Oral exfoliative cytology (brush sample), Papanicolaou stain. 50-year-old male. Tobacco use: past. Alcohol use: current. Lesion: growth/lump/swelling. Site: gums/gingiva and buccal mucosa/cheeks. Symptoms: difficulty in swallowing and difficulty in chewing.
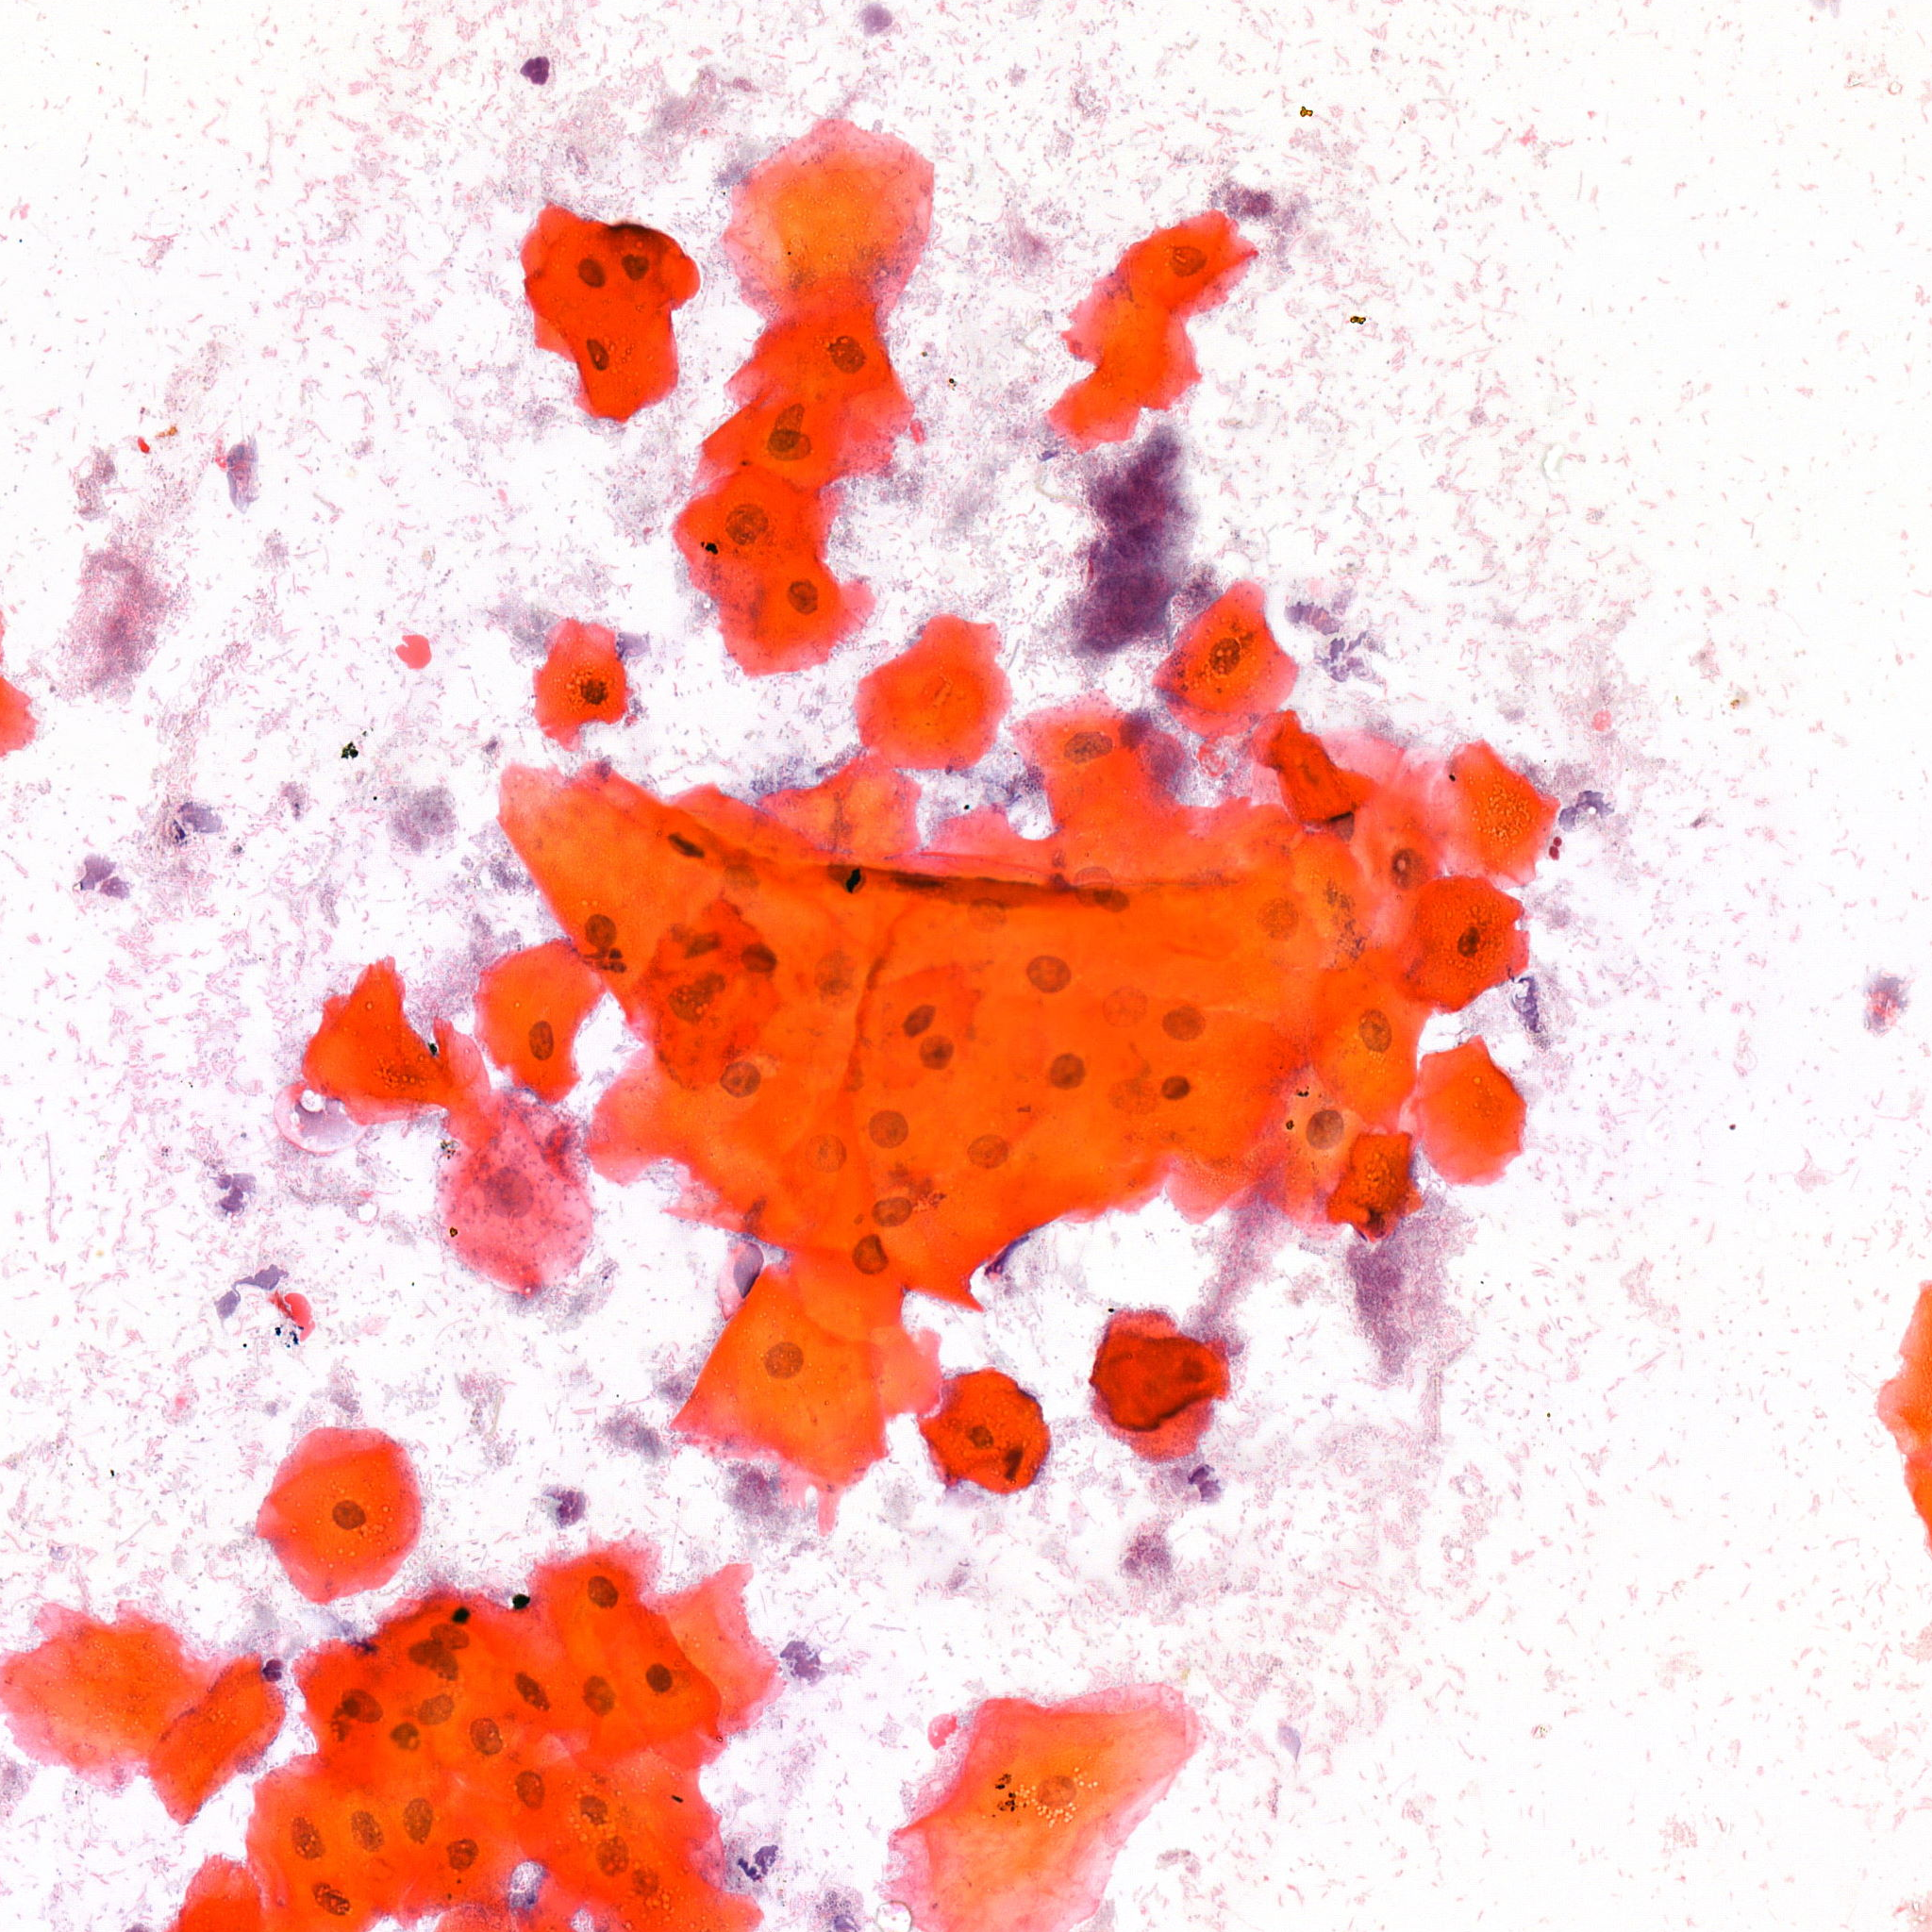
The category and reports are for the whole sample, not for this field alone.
The sample was graded category I on a scale from I to IV: benign squamous cells without atypia.
Patient's initial cytology report: Focal dense lymphocytic infiltrate with fibrosis.
Review of this slide: Normal, uneven smear.
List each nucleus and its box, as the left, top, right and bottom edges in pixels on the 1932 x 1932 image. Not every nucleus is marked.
Nuclei: left=577, top=258, right=607, bottom=289; left=829, top=334, right=865, bottom=372; left=587, top=338, right=608, bottom=369; left=771, top=403, right=806, bottom=452; left=725, top=503, right=769, bottom=543; left=786, top=579, right=820, bottom=616; left=1208, top=636, right=1240, bottom=672; left=579, top=678, right=610, bottom=705; left=1064, top=732, right=1113, bottom=763; left=1391, top=848, right=1430, bottom=890; left=1073, top=866, right=1115, bottom=906; left=1103, top=891, right=1128, bottom=911; left=967, top=899, right=1006, bottom=932; left=1259, top=900, right=1298, bottom=939; left=584, top=914, right=618, bottom=951; left=684, top=934, right=723, bottom=956; left=743, top=942, right=779, bottom=973; left=1026, top=955, right=1071, bottom=993; left=821, top=977, right=858, bottom=1011; left=669, top=987, right=702, bottom=1024; left=1104, top=990, right=1146, bottom=1024; left=904, top=1006, right=935, bottom=1034; left=1161, top=1007, right=1206, bottom=1041; left=1357, top=1010, right=1391, bottom=1053; left=529, top=1019, right=553, bottom=1060; left=919, top=1036, right=954, bottom=1071; left=1049, top=1053, right=1084, bottom=1091; left=722, top=1061, right=761, bottom=1097; left=1161, top=1076, right=1191, bottom=1098; left=1110, top=1080, right=1157, bottom=1112; left=868, top=1110, right=908, bottom=1150; left=1306, top=1109, right=1344, bottom=1151; left=807, top=1132, right=846, bottom=1173; left=966, top=1135, right=1009, bottom=1170; left=483, top=1171, right=533, bottom=1219; left=871, top=1196, right=912, bottom=1227; left=856, top=1236, right=888, bottom=1273; left=764, top=1341, right=804, bottom=1380; left=968, top=1424, right=993, bottom=1449; left=333, top=1501, right=366, bottom=1528; left=586, top=1576, right=618, bottom=1610; left=430, top=1624, right=469, bottom=1649; left=408, top=1642, right=458, bottom=1679; left=645, top=1662, right=672, bottom=1693; left=513, top=1672, right=551, bottom=1712; left=581, top=1675, right=615, bottom=1716; left=338, top=1689, right=383, bottom=1724; left=416, top=1695, right=453, bottom=1724; left=470, top=1718, right=502, bottom=1754; left=515, top=1770, right=544, bottom=1812; left=1038, top=1776, right=1074, bottom=1807; left=579, top=1796, right=607, bottom=1822; left=403, top=1798, right=435, bottom=1847; left=346, top=1810, right=383, bottom=1851; left=289, top=1817, right=324, bottom=1860; left=444, top=1839, right=478, bottom=1872; left=594, top=1835, right=628, bottom=1877; left=632, top=1866, right=660, bottom=1899; left=313, top=1882, right=349, bottom=1916